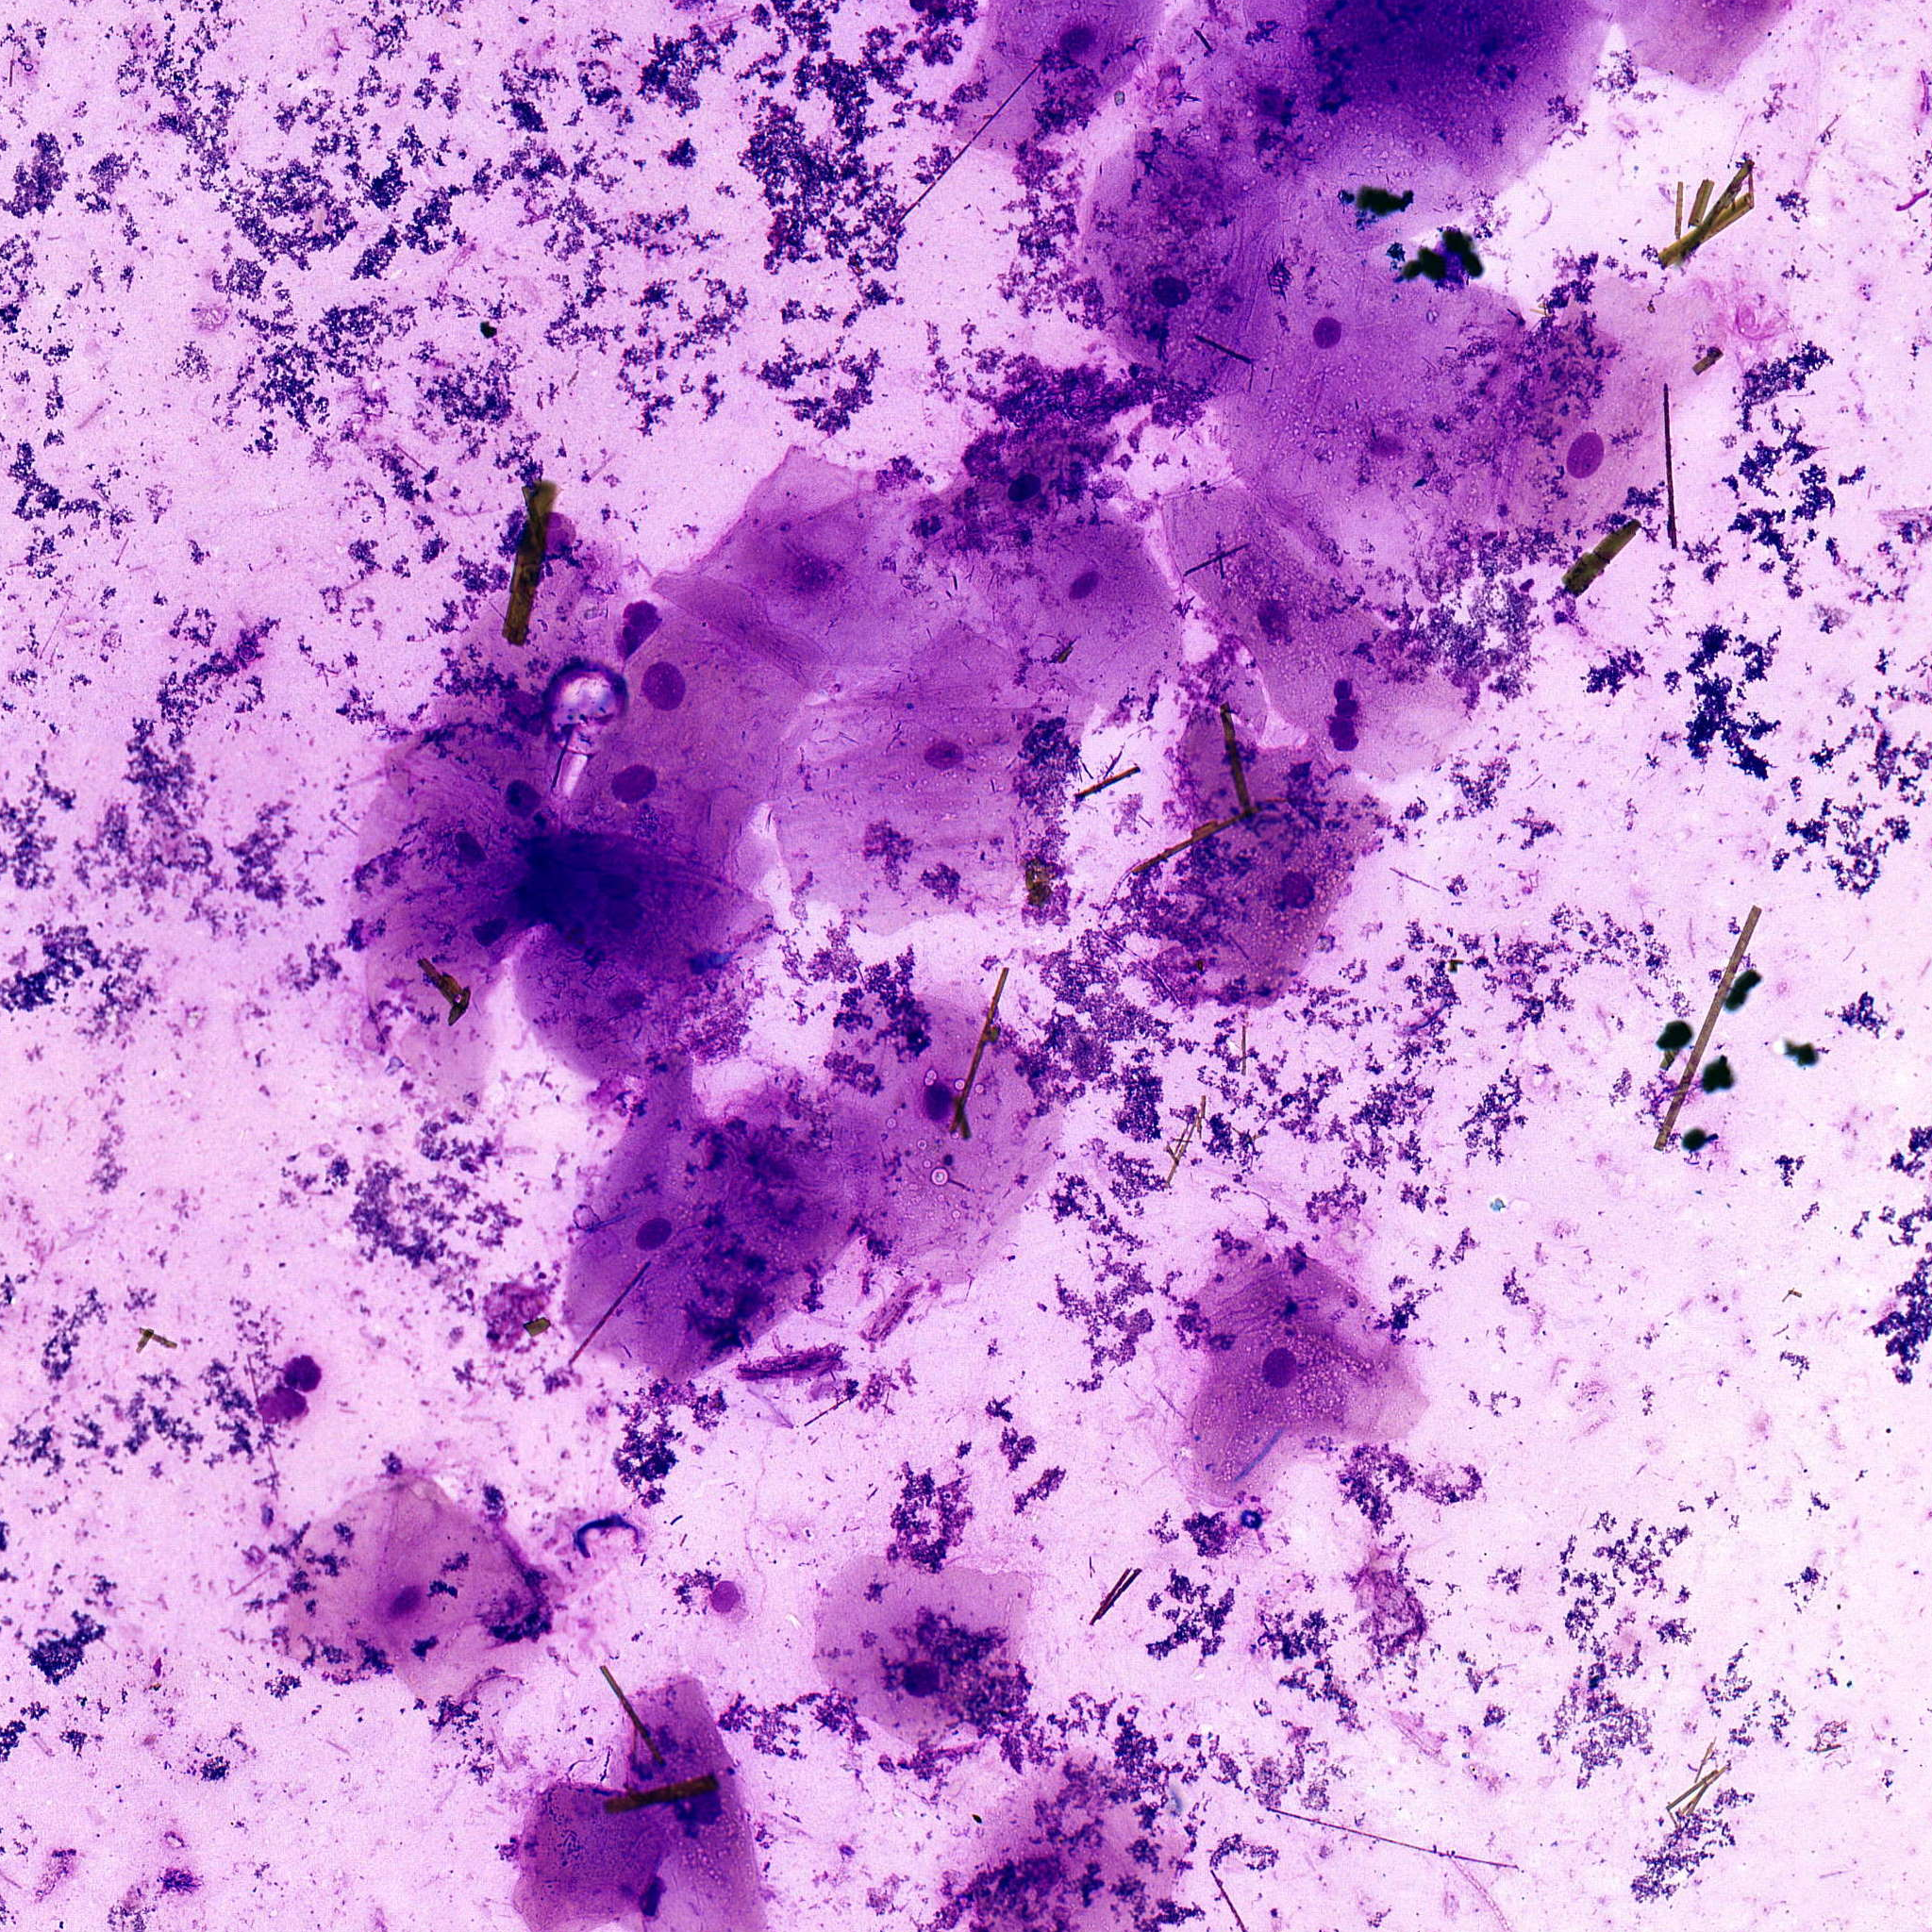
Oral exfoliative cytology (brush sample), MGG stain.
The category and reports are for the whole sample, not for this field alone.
Sample category I (scale I to IV): benign squamous cells without atypia.
First report, for the patient: Normal.
Second report, for this slide: NILM.
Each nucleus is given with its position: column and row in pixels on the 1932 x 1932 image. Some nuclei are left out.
Nuclei: column 1076, row 41; column 1170, row 292; column 1327, row 333; column 1584, row 455; column 1025, row 487; column 1083, row 585; column 1274, row 621; column 664, row 686; column 943, row 756; column 634, row 784; column 524, row 798; column 1296, row 891; column 625, row 914; column 937, row 1101; column 654, row 1233; column 748, row 1300; column 1278, row 1367; column 406, row 1602; column 922, row 1679